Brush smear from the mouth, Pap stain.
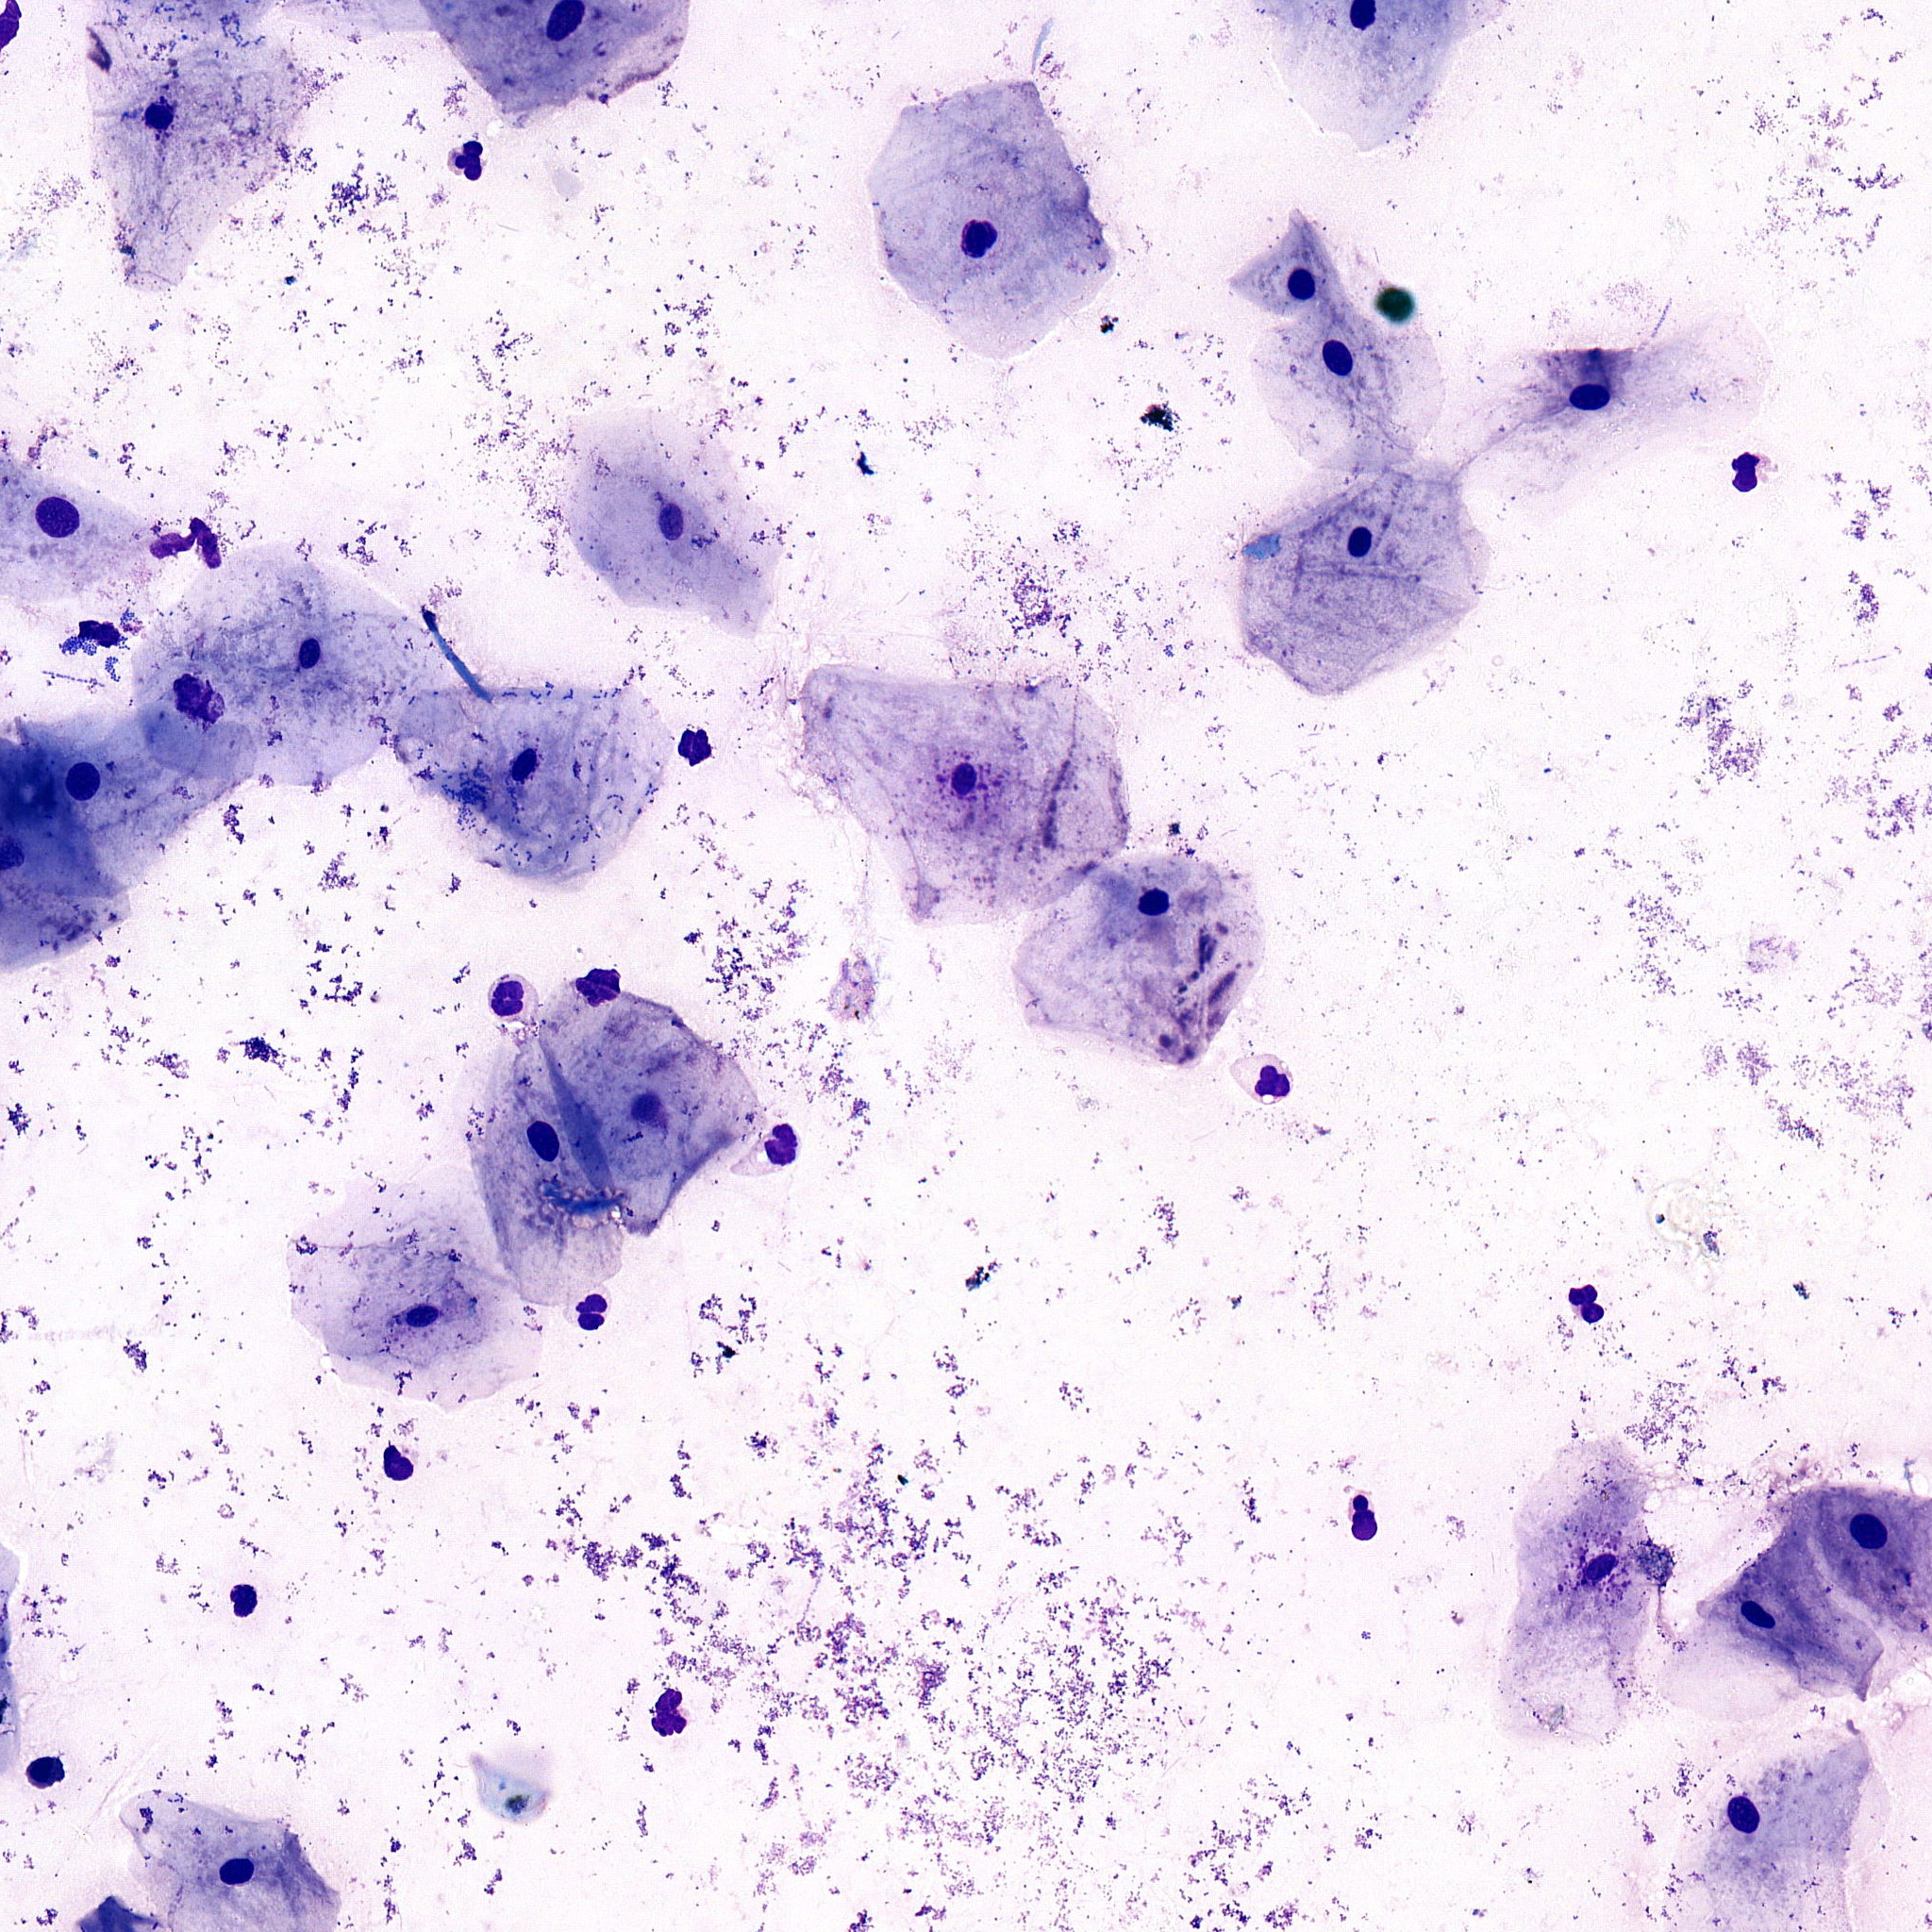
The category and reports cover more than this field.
Cytological category of the sample: I of IV, benign squamous cells without atypia.
Patient's initial cytology report: Normal.
Review of this slide: NILM.
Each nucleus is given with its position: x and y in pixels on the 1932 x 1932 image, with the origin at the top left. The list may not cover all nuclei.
Nuclei: x=1362, y=15; x=566, y=20; x=159, y=114; x=980, y=239; x=1301, y=284; x=1338, y=358; x=1590, y=398; x=58, y=517; x=672, y=522; x=1359, y=542; x=309, y=654; x=524, y=764; x=963, y=778; x=83, y=781; x=12, y=858; x=1153, y=902; x=647, y=1107; x=542, y=1140; x=422, y=1316; x=1868, y=1531; x=1601, y=1567; x=1758, y=1615; x=1742, y=1814; x=236, y=1872